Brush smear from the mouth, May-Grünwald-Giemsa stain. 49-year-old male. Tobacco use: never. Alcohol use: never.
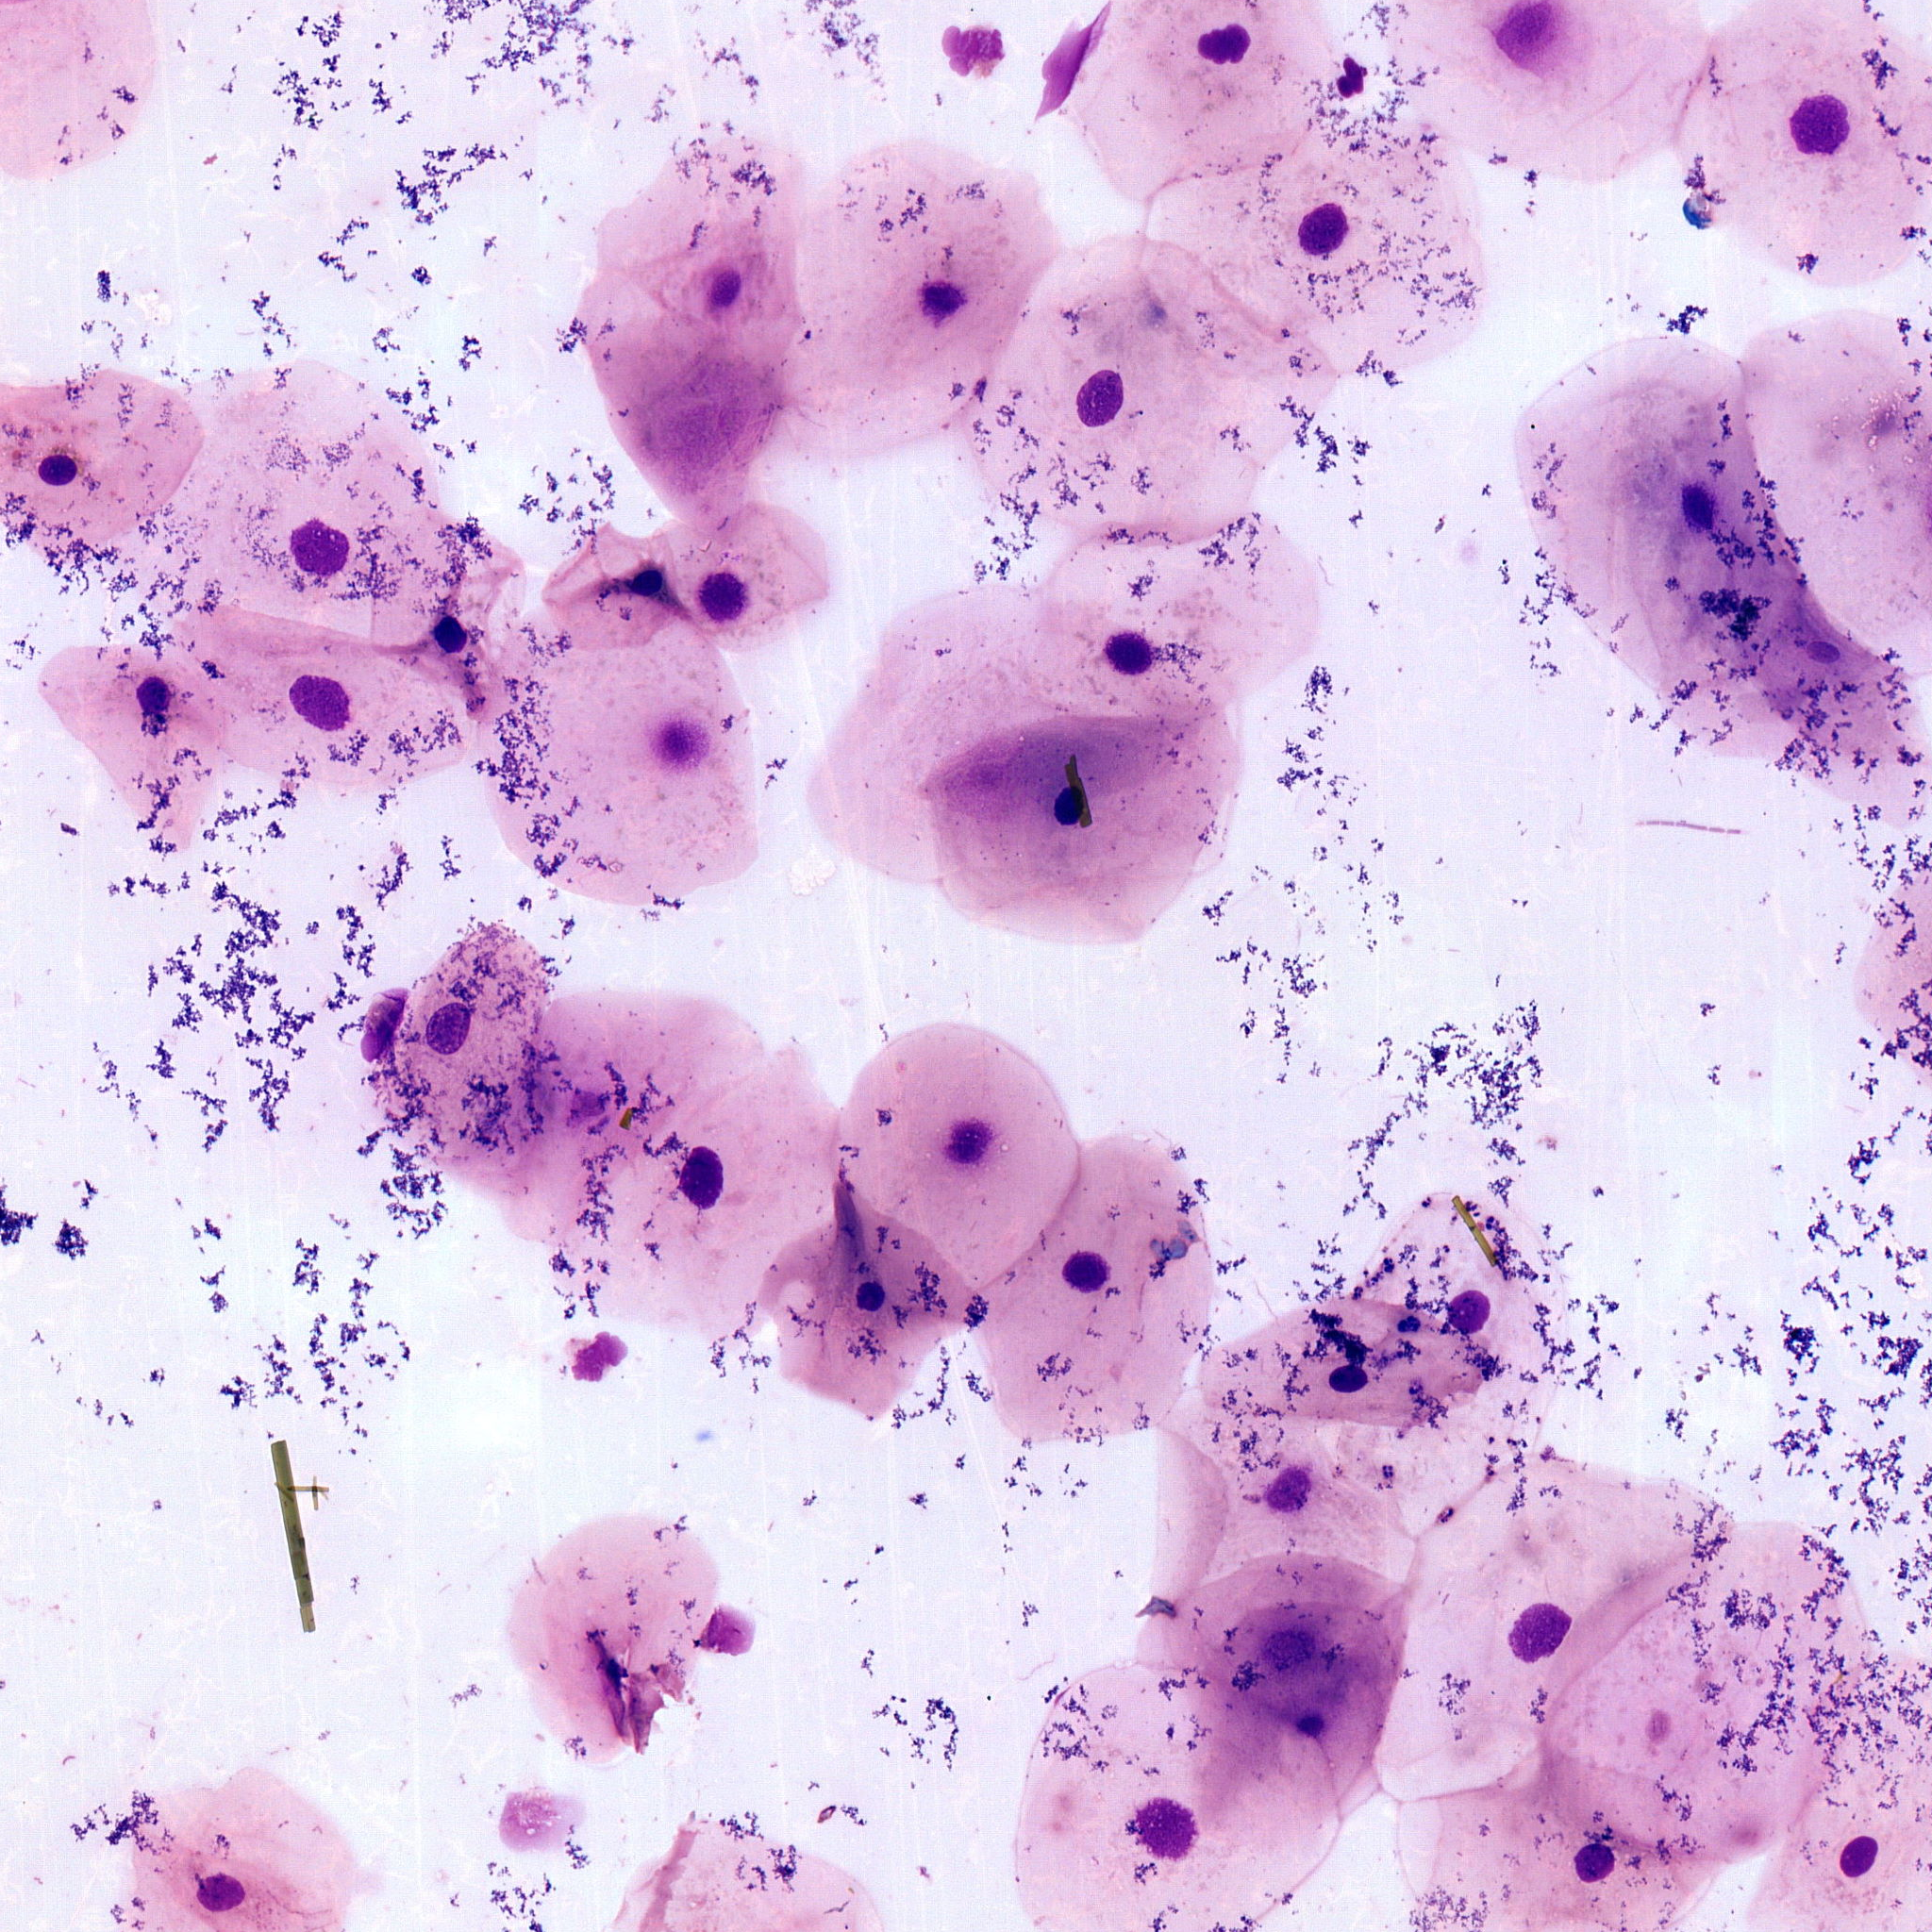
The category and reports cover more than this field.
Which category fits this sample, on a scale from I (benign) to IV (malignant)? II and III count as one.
Category I: normal or benign squamous epithelial cells, no cytological atypia.
First report, for the patient: Normal.
Second report, for this slide: NILM.
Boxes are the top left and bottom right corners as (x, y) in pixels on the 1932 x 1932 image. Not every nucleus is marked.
Nuclei: (1197, 24), (1250, 64); (1790, 94), (1849, 155); (1297, 203), (1349, 257); (708, 269), (741, 309); (925, 284), (962, 313); (1075, 369), (1124, 426); (37, 453), (78, 486); (1681, 487), (1711, 529); (292, 519), (347, 573); (628, 567), (666, 598); (697, 571), (748, 622); (430, 614), (467, 653); (1807, 640), (1840, 664); (1104, 631), (1154, 675); (136, 675), (170, 712); (289, 675), (350, 731); (1055, 787), (1083, 824); (425, 1001), (472, 1055); (944, 1120), (992, 1164); (678, 1146), (724, 1208); (1061, 1250), (1109, 1292); (856, 1280), (886, 1311); (1446, 1290), (1490, 1336); (1328, 1363), (1368, 1393); (1262, 1465), (1311, 1512); (1510, 1603), (1569, 1662); (1266, 1631), (1315, 1668); (1139, 1798), (1195, 1858); (1838, 1835), (1878, 1878); (1574, 1840), (1615, 1883); (197, 1874), (245, 1912)